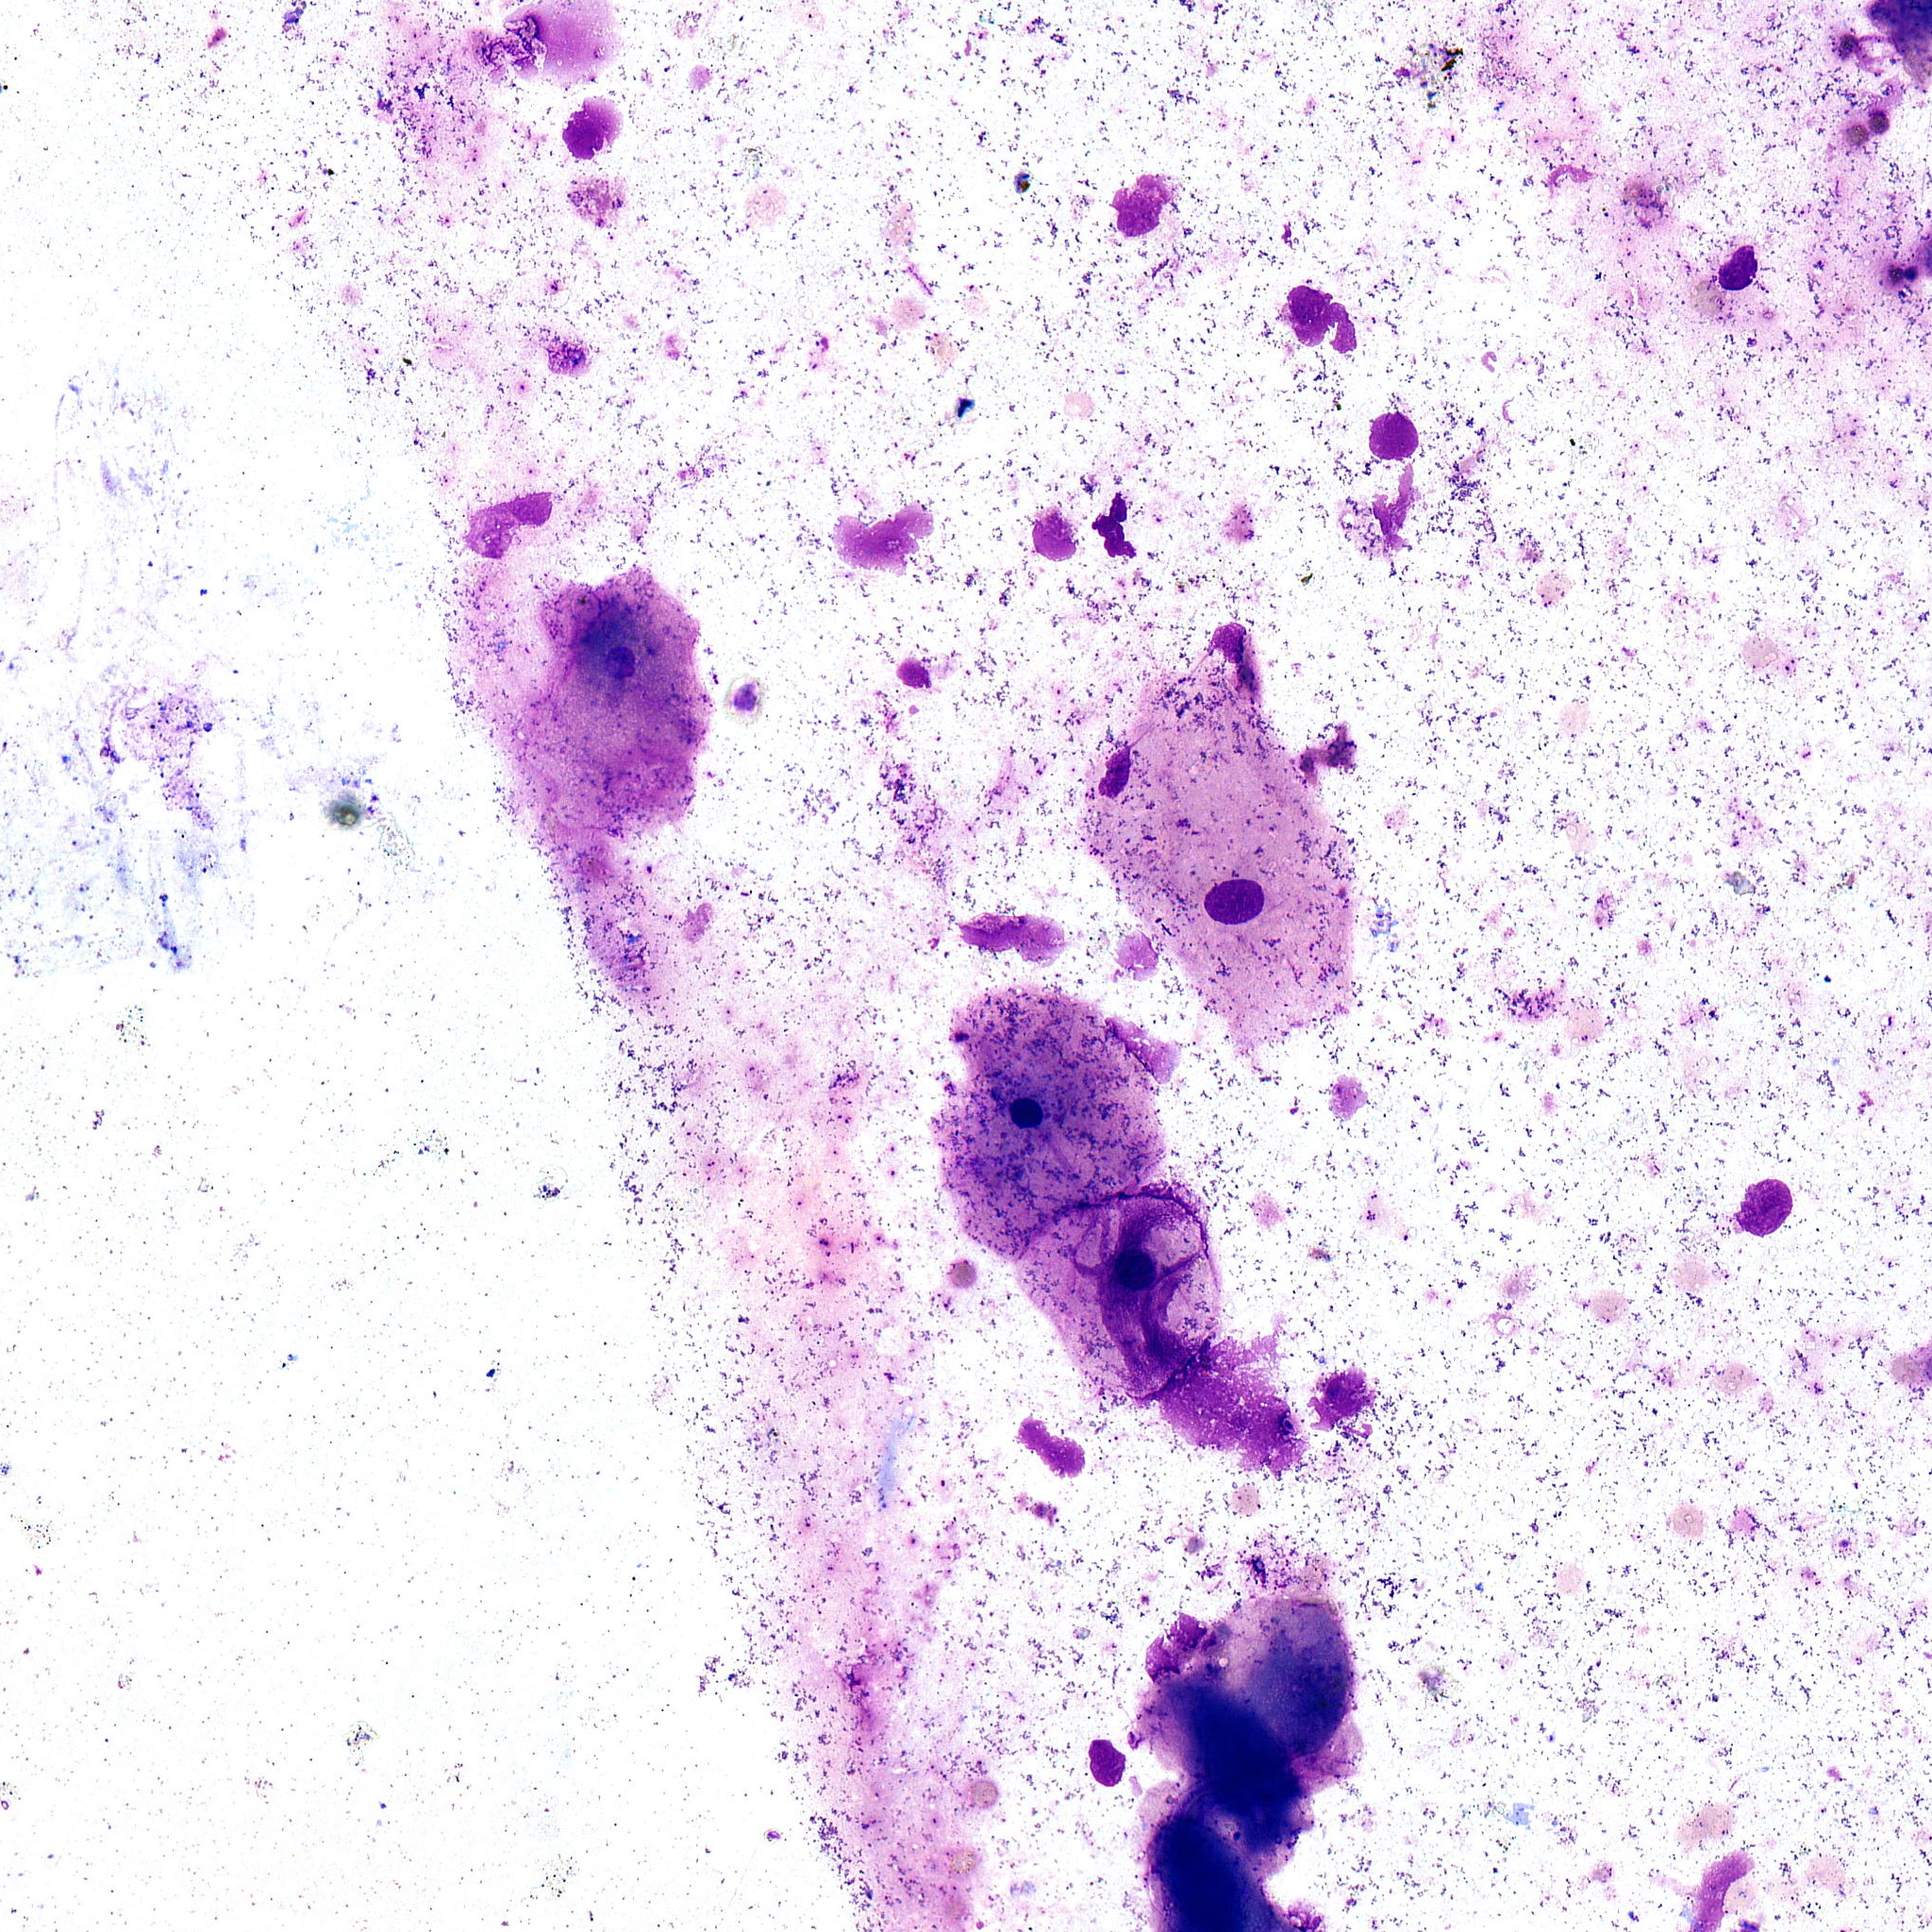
Brush smear from the mouth, MGG stain.
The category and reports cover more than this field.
Sample category I (scale I to IV): benign squamous cells without atypia.
First report, for the patient: Normal.
Second report, for this slide: Normal.
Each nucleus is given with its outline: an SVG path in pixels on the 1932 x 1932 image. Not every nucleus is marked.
- d="M608 653V671L612 675L632 676L634 675L636 657L629 647H616Z": cell nucleus
- d="M1204 898V908L1207 914L1213 920L1224 924L1245 922L1257 915L1263 906V893L1260 886L1257 882L1248 879H1231L1214 884Z": cell nucleus
- d="M1009 1103L1011 1120L1019 1127H1036V1124H1040L1042 1112L1035 1100L1018 1098Z": cell nucleus
- d="M1116 1258L1117 1277L1132 1290L1151 1289L1158 1277V1268L1144 1250H1127Z": cell nucleus